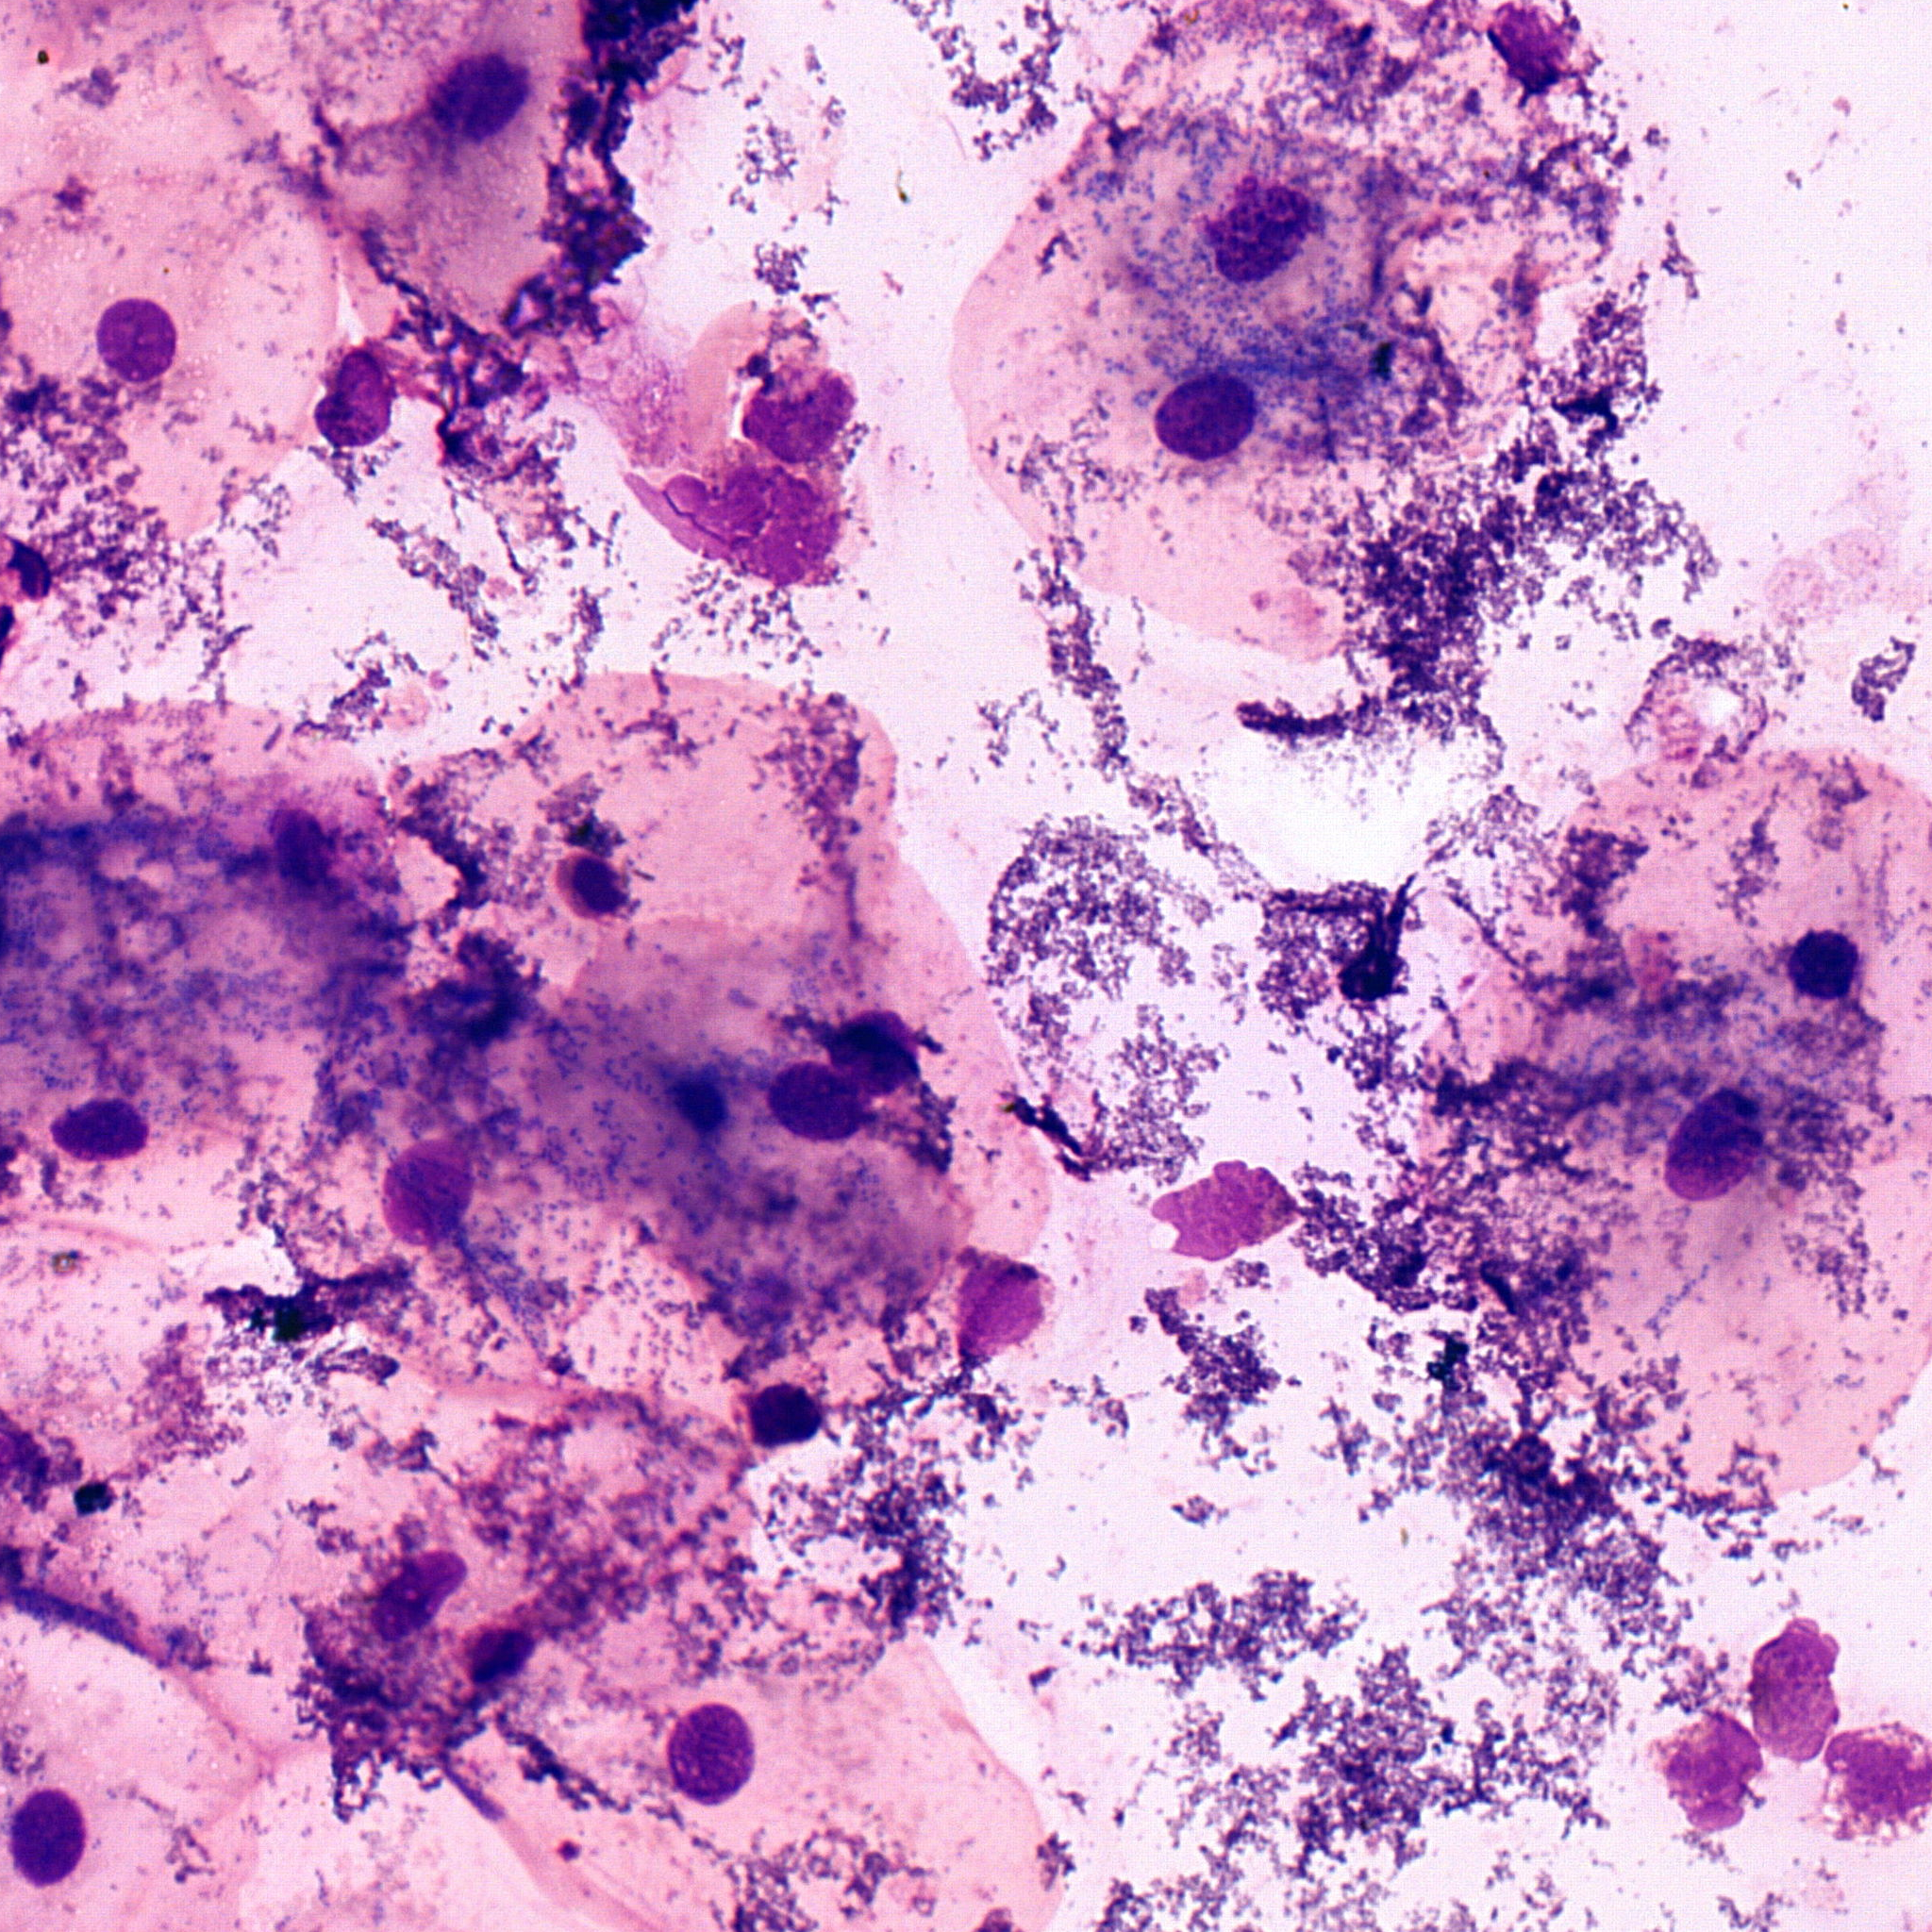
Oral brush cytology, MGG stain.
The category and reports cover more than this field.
Cytological category of the sample: I of IV, normal or benign squamous epithelial cells, no cytological atypia.
First report, for the patient: Normal.
Second report, for this slide: NILM.
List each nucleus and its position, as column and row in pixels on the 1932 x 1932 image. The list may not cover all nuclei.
Nuclei: column 482, row 96; column 1262, row 233; column 136, row 340; column 354, row 396; column 1204, row 416; column 300, row 846; column 1823, row 965; column 814, row 1102; column 99, row 1129; column 1715, row 1145; column 428, row 1192; column 418, row 1596; column 711, row 1753; column 47, row 1837